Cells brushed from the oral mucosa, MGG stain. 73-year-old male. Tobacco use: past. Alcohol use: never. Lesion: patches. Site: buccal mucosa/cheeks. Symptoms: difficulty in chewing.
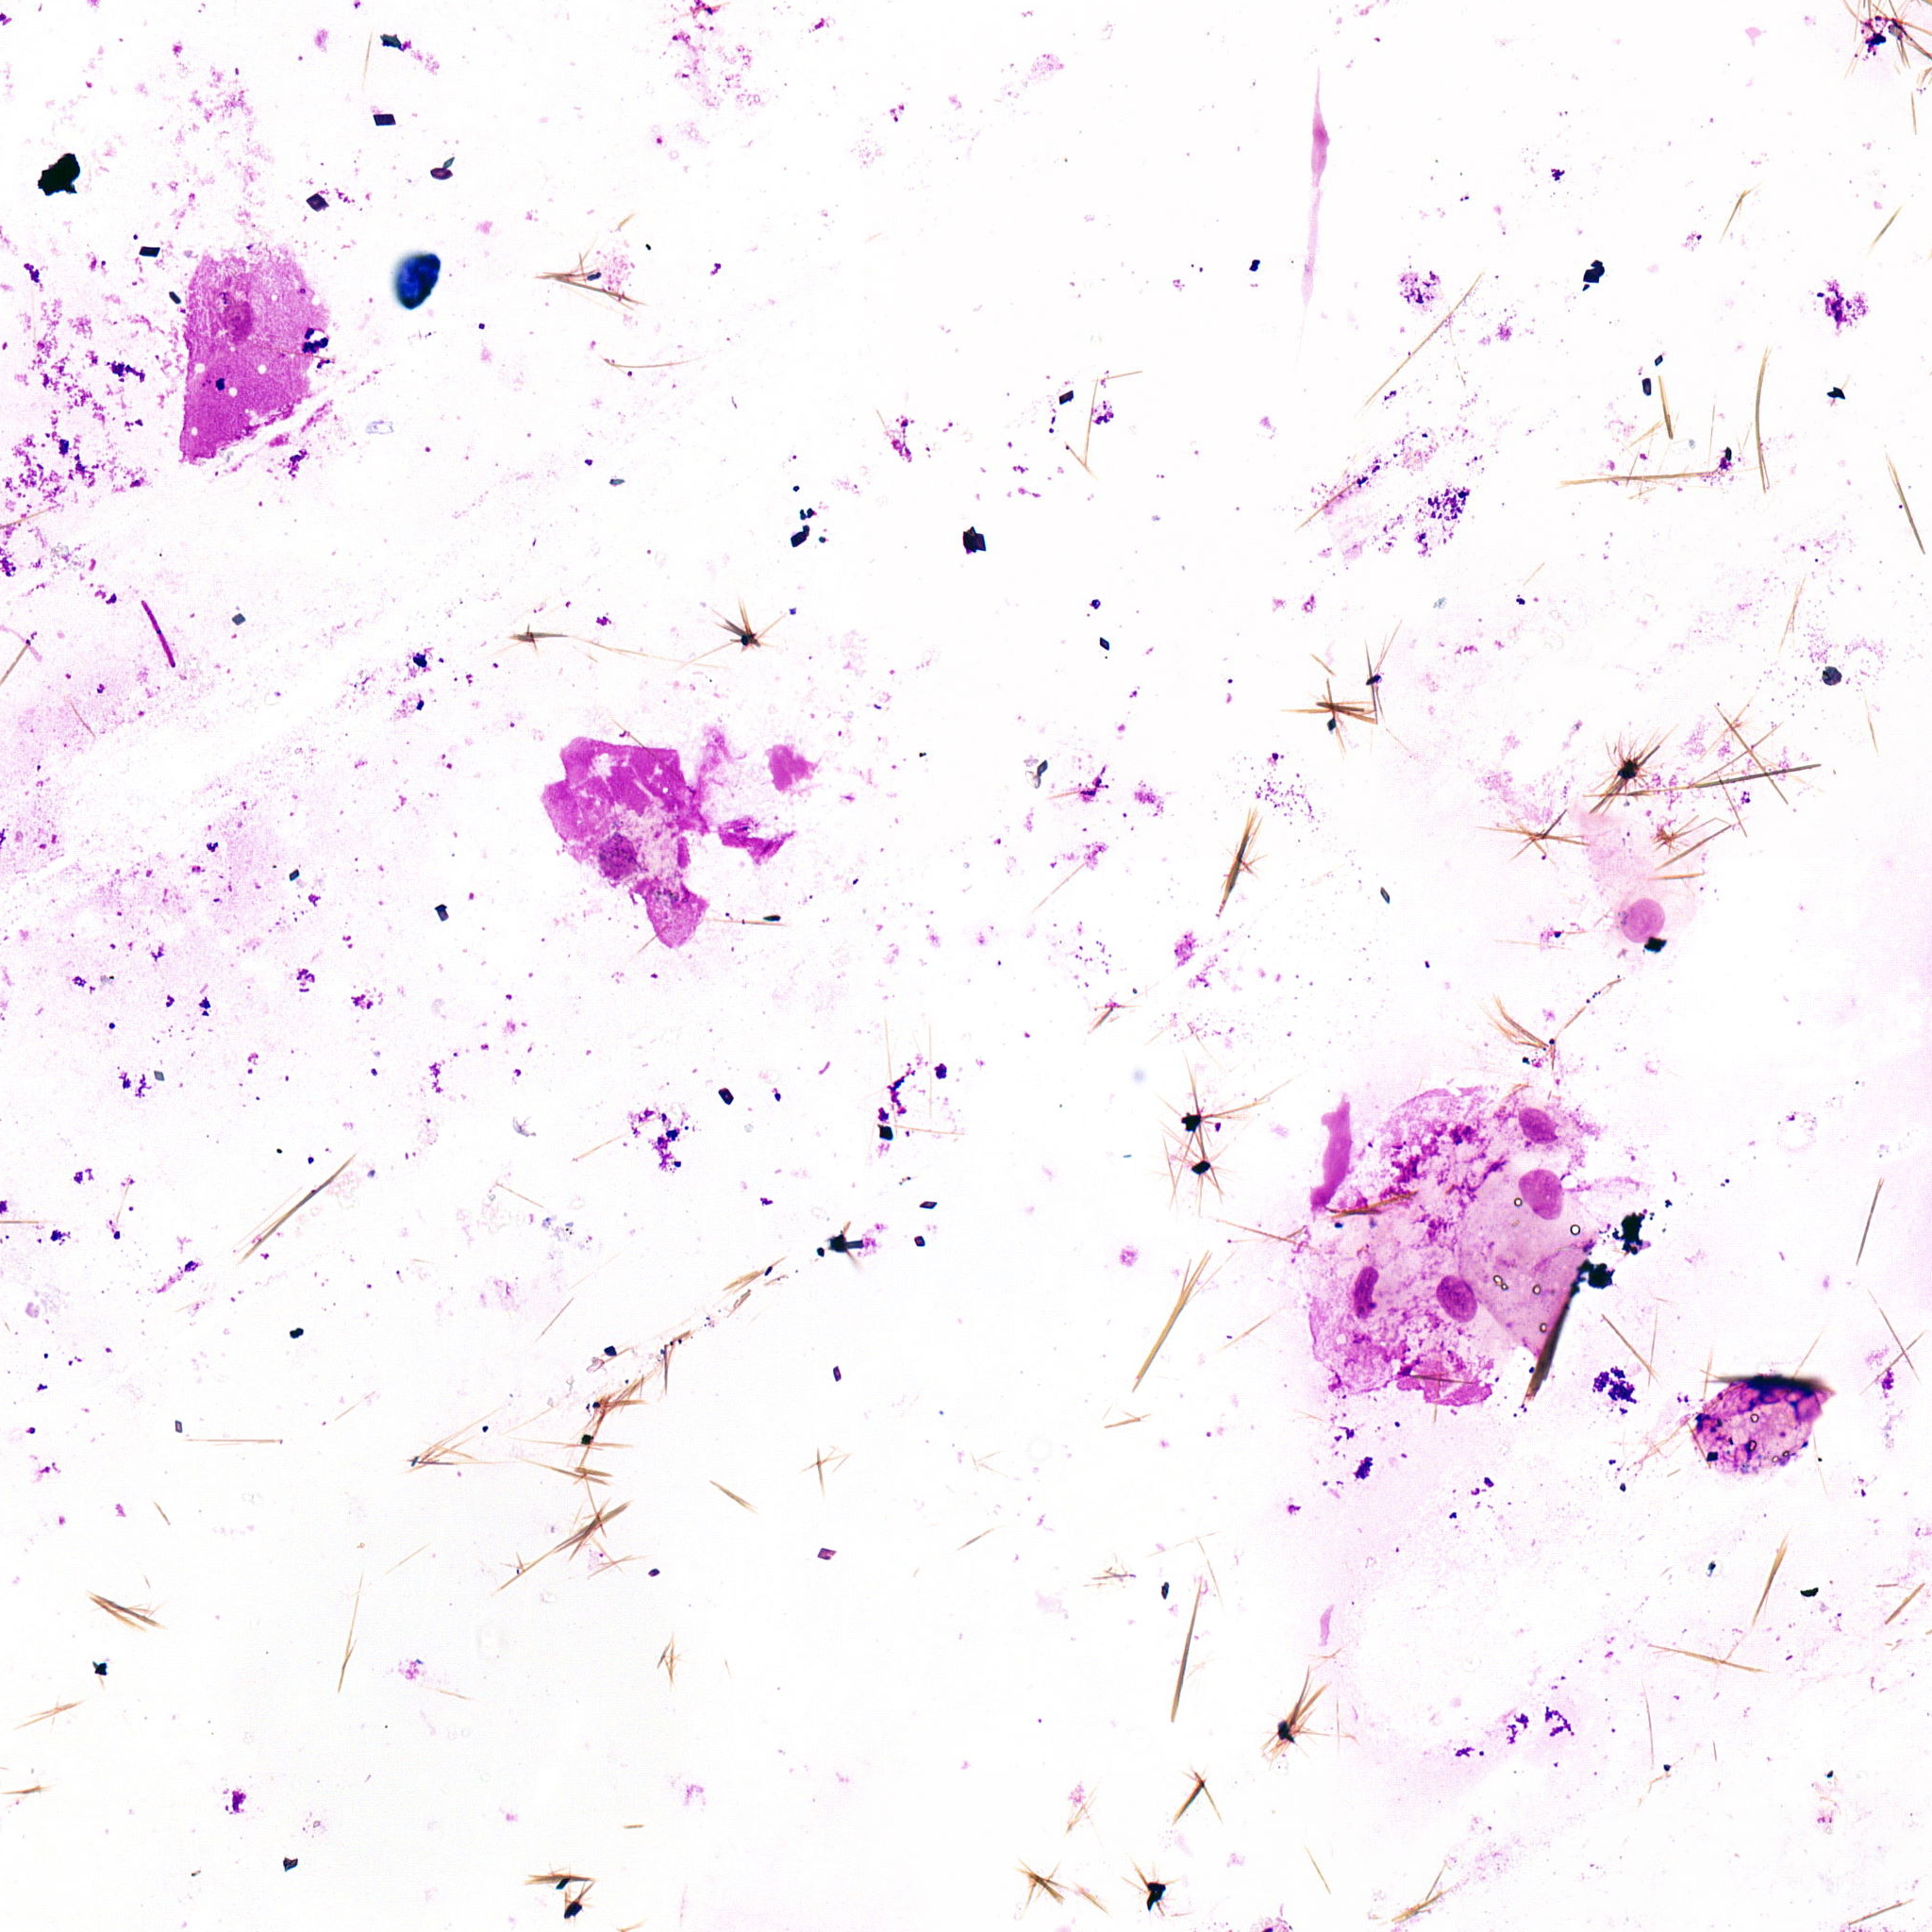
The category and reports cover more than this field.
Sample category I (scale I to IV): normal or benign squamous epithelial cells, no cytological atypia.
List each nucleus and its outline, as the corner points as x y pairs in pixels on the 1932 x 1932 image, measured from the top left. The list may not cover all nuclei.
Nucleus at [225 309 225 325 230 331 232 340 236 343 242 343 252 330 251 306 245 300 239 300 234 301]
Nucleus at [598 849 598 866 605 878 625 879 635 873 636 857 634 847 628 839 619 835 619 833 614 833 608 839 602 841]
Nucleus at [1622 919 1622 931 1634 943 1644 943 1652 941 1663 927 1662 909 1654 900 1641 900 1633 903 1626 909 1626 914]
Nucleus at [1518 1113 1518 1128 1529 1141 1547 1143 1556 1140 1555 1121 1549 1116 1535 1108 1524 1108]
Nucleus at [1519 1179 1520 1191 1524 1198 1539 1218 1559 1219 1561 1217 1563 1212 1563 1187 1556 1173 1546 1169 1531 1169]
Nucleus at [1354 1288 1355 1312 1360 1319 1368 1320 1374 1310 1373 1291 1378 1280 1378 1273 1371 1266 1364 1267 1360 1271]
Nucleus at [1436 1290 1437 1302 1445 1314 1462 1323 1469 1323 1473 1319 1476 1307 1476 1297 1474 1295 1474 1291 1468 1282 1458 1276 1444 1276 1441 1279]
Original report on the patient: Normal.
Later read of this slide: NILM.